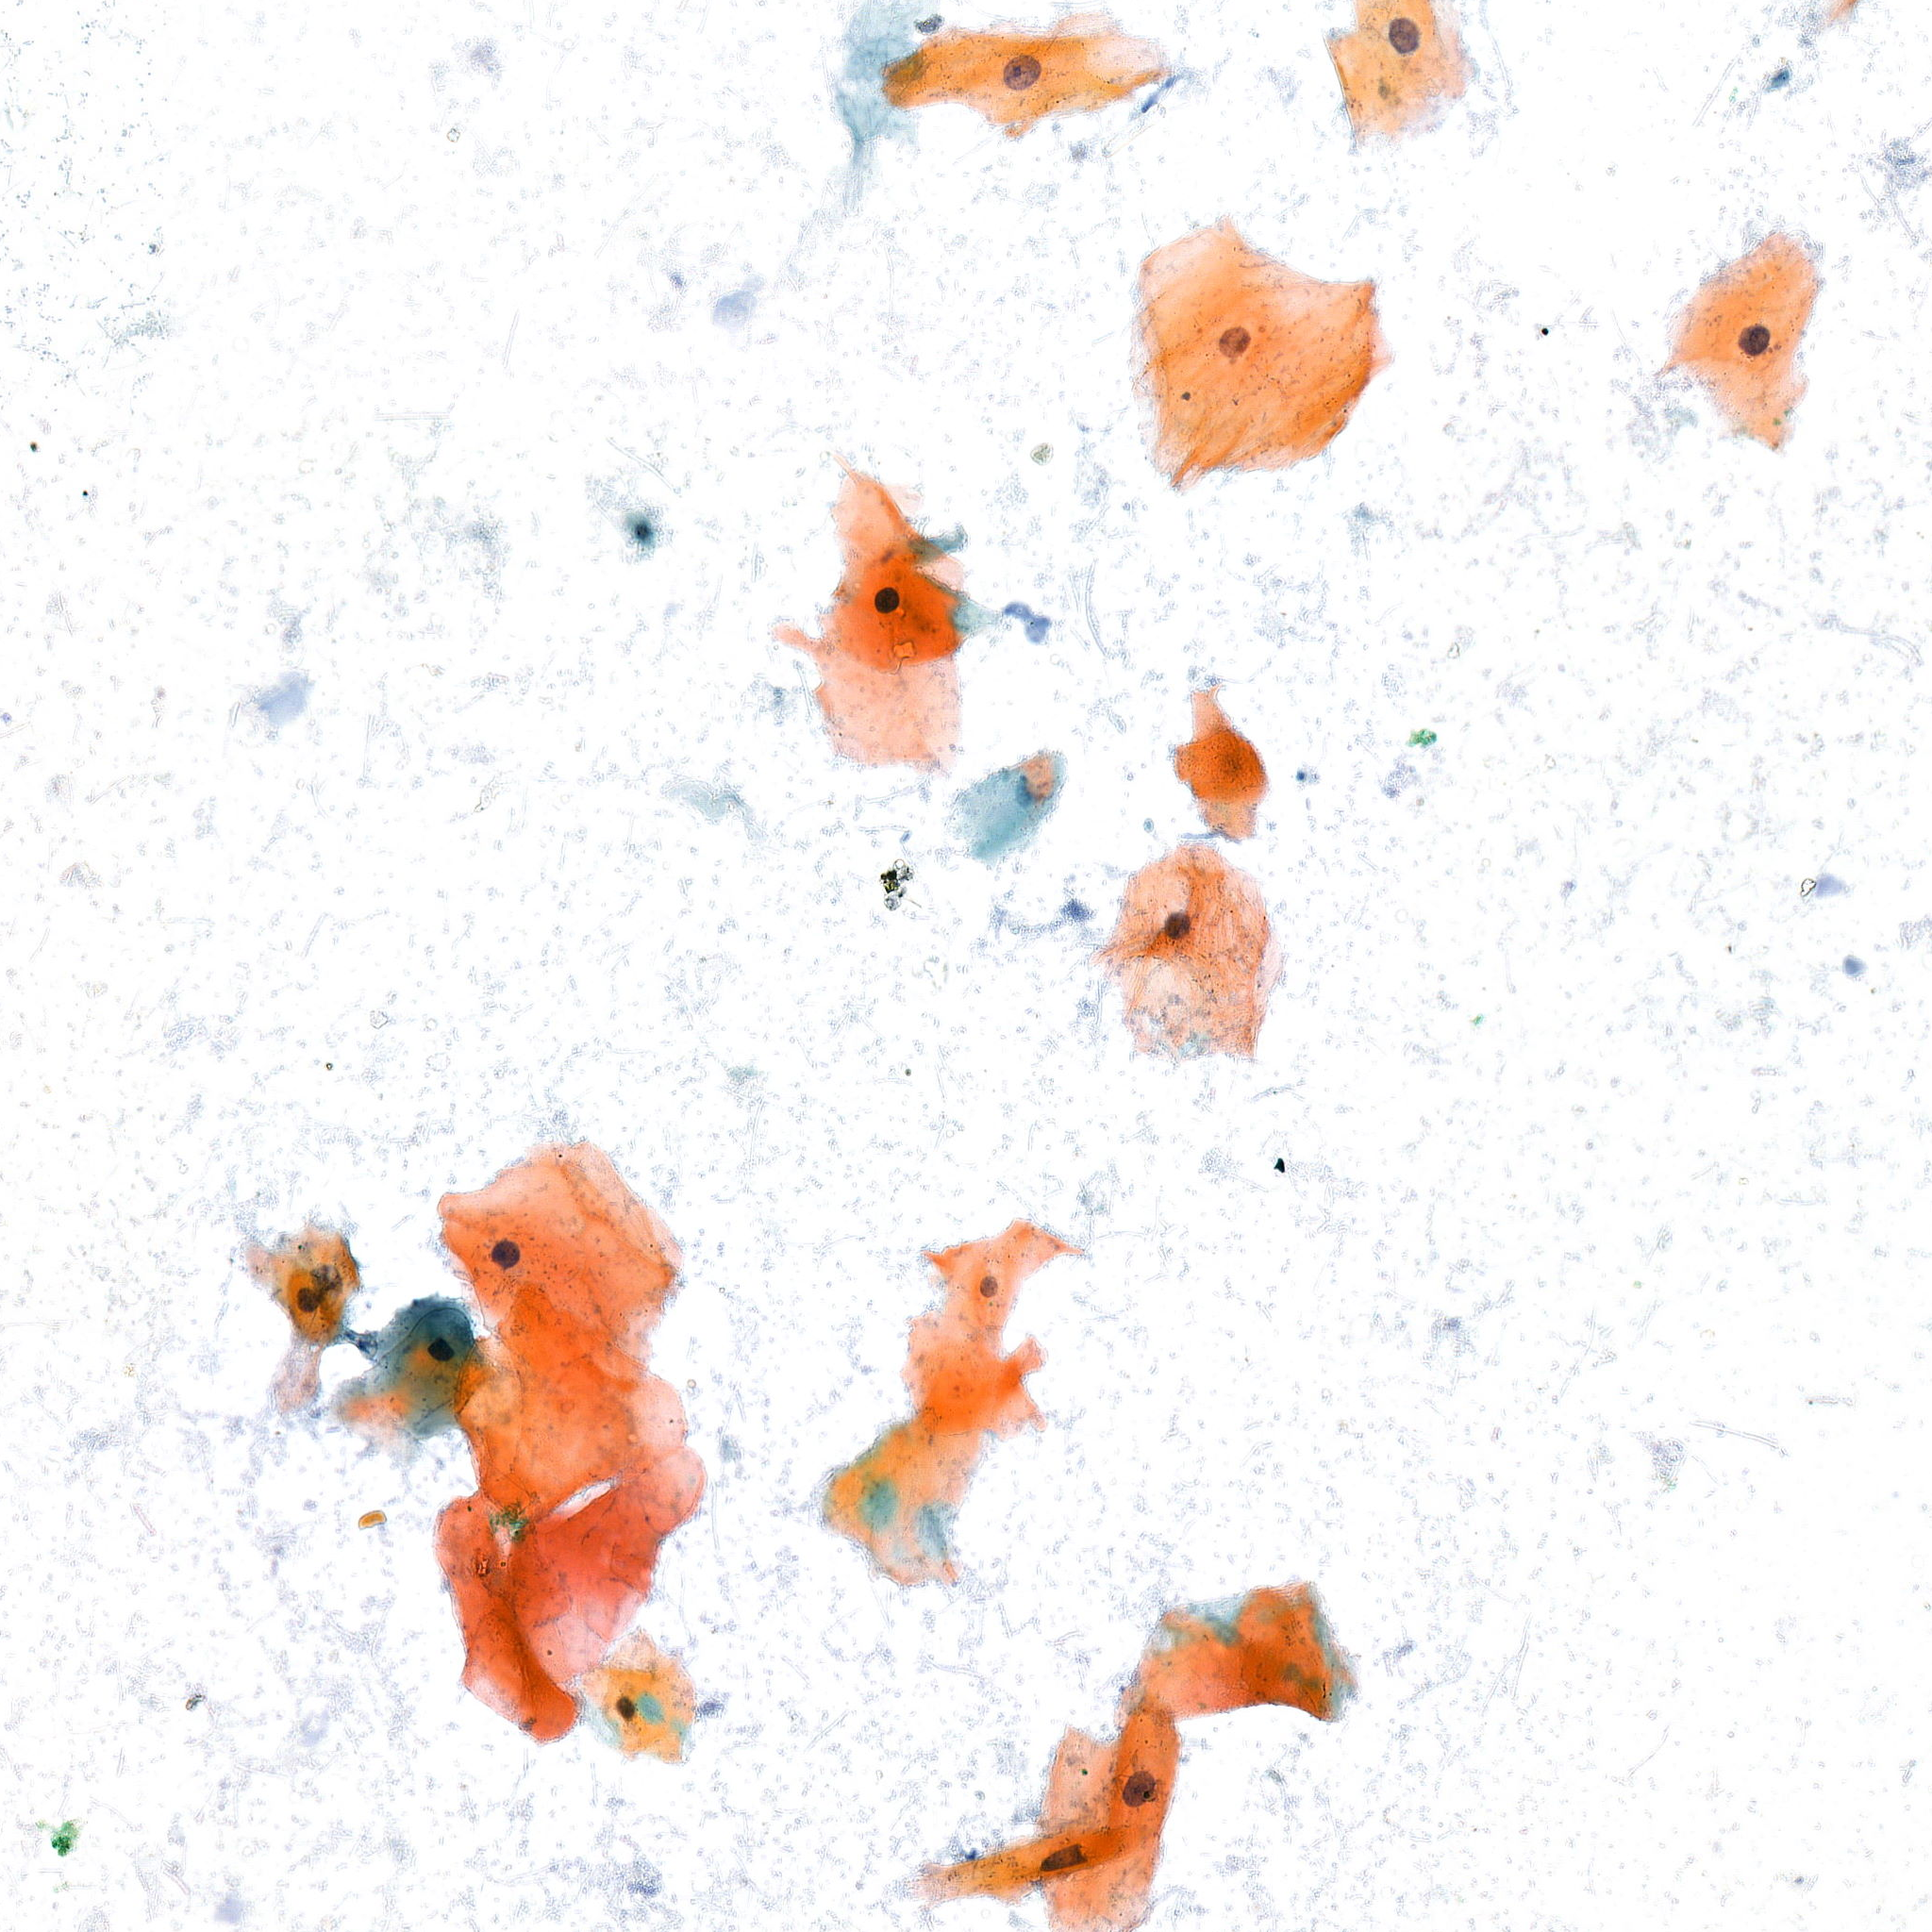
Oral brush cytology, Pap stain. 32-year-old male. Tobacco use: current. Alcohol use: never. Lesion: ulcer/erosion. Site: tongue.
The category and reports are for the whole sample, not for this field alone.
Sample category I (scale I to IV): benign squamous cells without atypia.
First report, for the patient: Normal.
Second report, for this slide: NILM.
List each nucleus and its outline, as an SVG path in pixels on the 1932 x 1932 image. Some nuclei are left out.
Nucleus at d="M1389 26L1390 43L1397 53L1413 55L1418 52L1421 47V27L1415 19L1397 17L1391 22Z"
Nucleus at d="M1003 72L1005 83L1009 88L1022 92L1039 79L1042 64L1029 55H1022L1011 59Z"
Nucleus at d="M1738 340L1739 346L1743 351L1751 356H1756L1768 344L1771 331L1762 325L1753 324L1746 326L1740 332Z"
Nucleus at d="M1220 340L1221 352L1230 359H1237L1242 357L1251 345V337L1248 331L1241 325L1227 329L1222 334Z"
Nucleus at d="M874 596V608L880 613L895 611L900 606L899 595L894 587L883 588Z"
Nucleus at d="M1164 924L1165 933L1171 938H1185L1191 929L1190 917L1185 911L1176 910L1171 912Z"
Nucleus at d="M493 1245L491 1257L495 1263L511 1269L519 1261L520 1247L514 1241H500Z"
Nucleus at d="M979 1281V1292L982 1296L991 1297L997 1292L998 1281L996 1277L985 1276Z"
Nucleus at d="M298 1296V1308L301 1311H310L317 1307V1295L311 1290L302 1289Z"
Nucleus at d="M427 1347V1351L439 1360H450L454 1357L453 1349L441 1339L435 1340Z"
Nucleus at d="M615 1702L616 1711L626 1723H630L635 1711V1705L632 1700L628 1696L623 1695Z"
Nucleus at d="M1122 1792L1123 1802L1130 1808H1137L1147 1802L1155 1793L1157 1781L1150 1772L1136 1771Z"